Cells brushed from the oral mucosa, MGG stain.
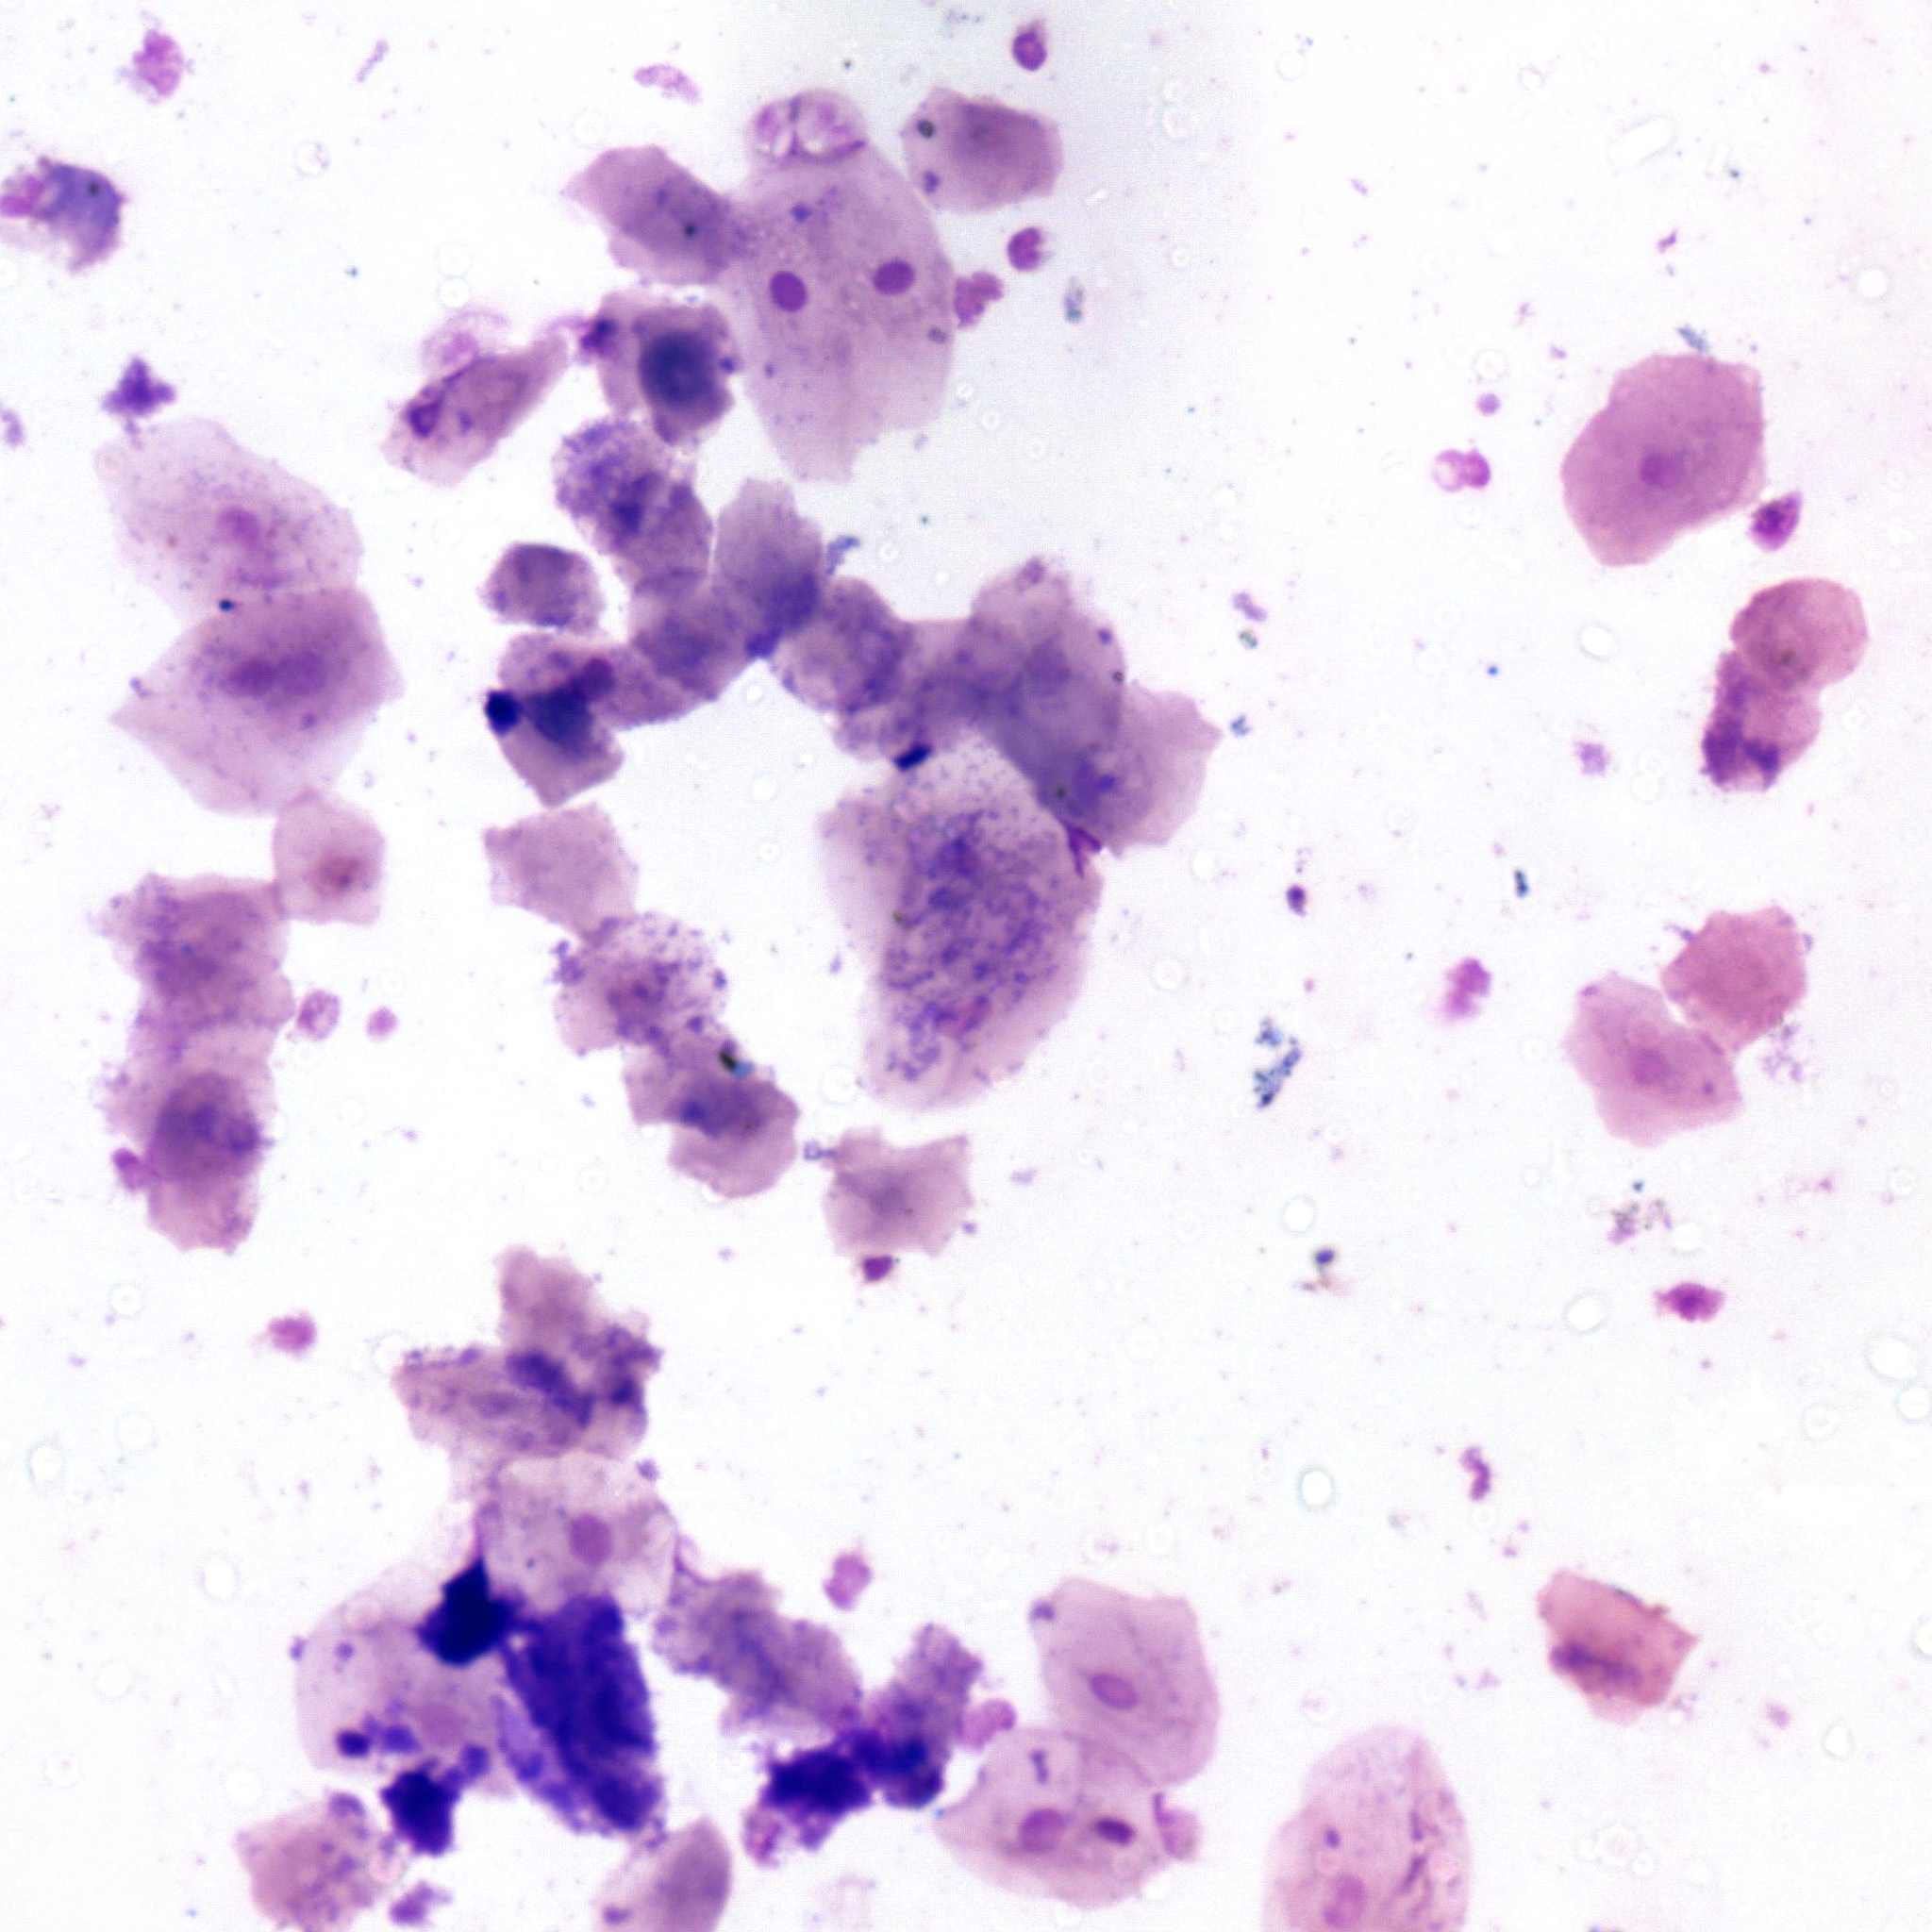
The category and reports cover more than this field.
Sample category I (scale I to IV): normal or benign squamous epithelial cells, no cytological atypia.
Original report on the patient: Normal.
Later read of this slide: Inflammation.
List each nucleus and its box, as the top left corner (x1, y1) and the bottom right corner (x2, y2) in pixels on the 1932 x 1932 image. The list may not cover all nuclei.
Nuclei: x1=874, y1=262, x2=914, y2=293; x1=771, y1=272, x2=807, y2=309; x1=643, y1=332, x2=712, y2=400; x1=1642, y1=454, x2=1682, y2=488; x1=276, y1=655, x2=327, y2=695; x1=226, y1=659, x2=273, y2=694; x1=580, y1=658, x2=613, y2=700; x1=936, y1=994, x2=988, y2=1038; x1=1631, y1=1046, x2=1667, y2=1084; x1=565, y1=1511, x2=611, y2=1565; x1=1088, y1=1671, x2=1137, y2=1709; x1=1020, y1=1807, x2=1064, y2=1855; x1=1093, y1=1816, x2=1135, y2=1846; x1=1324, y1=1876, x2=1365, y2=1932